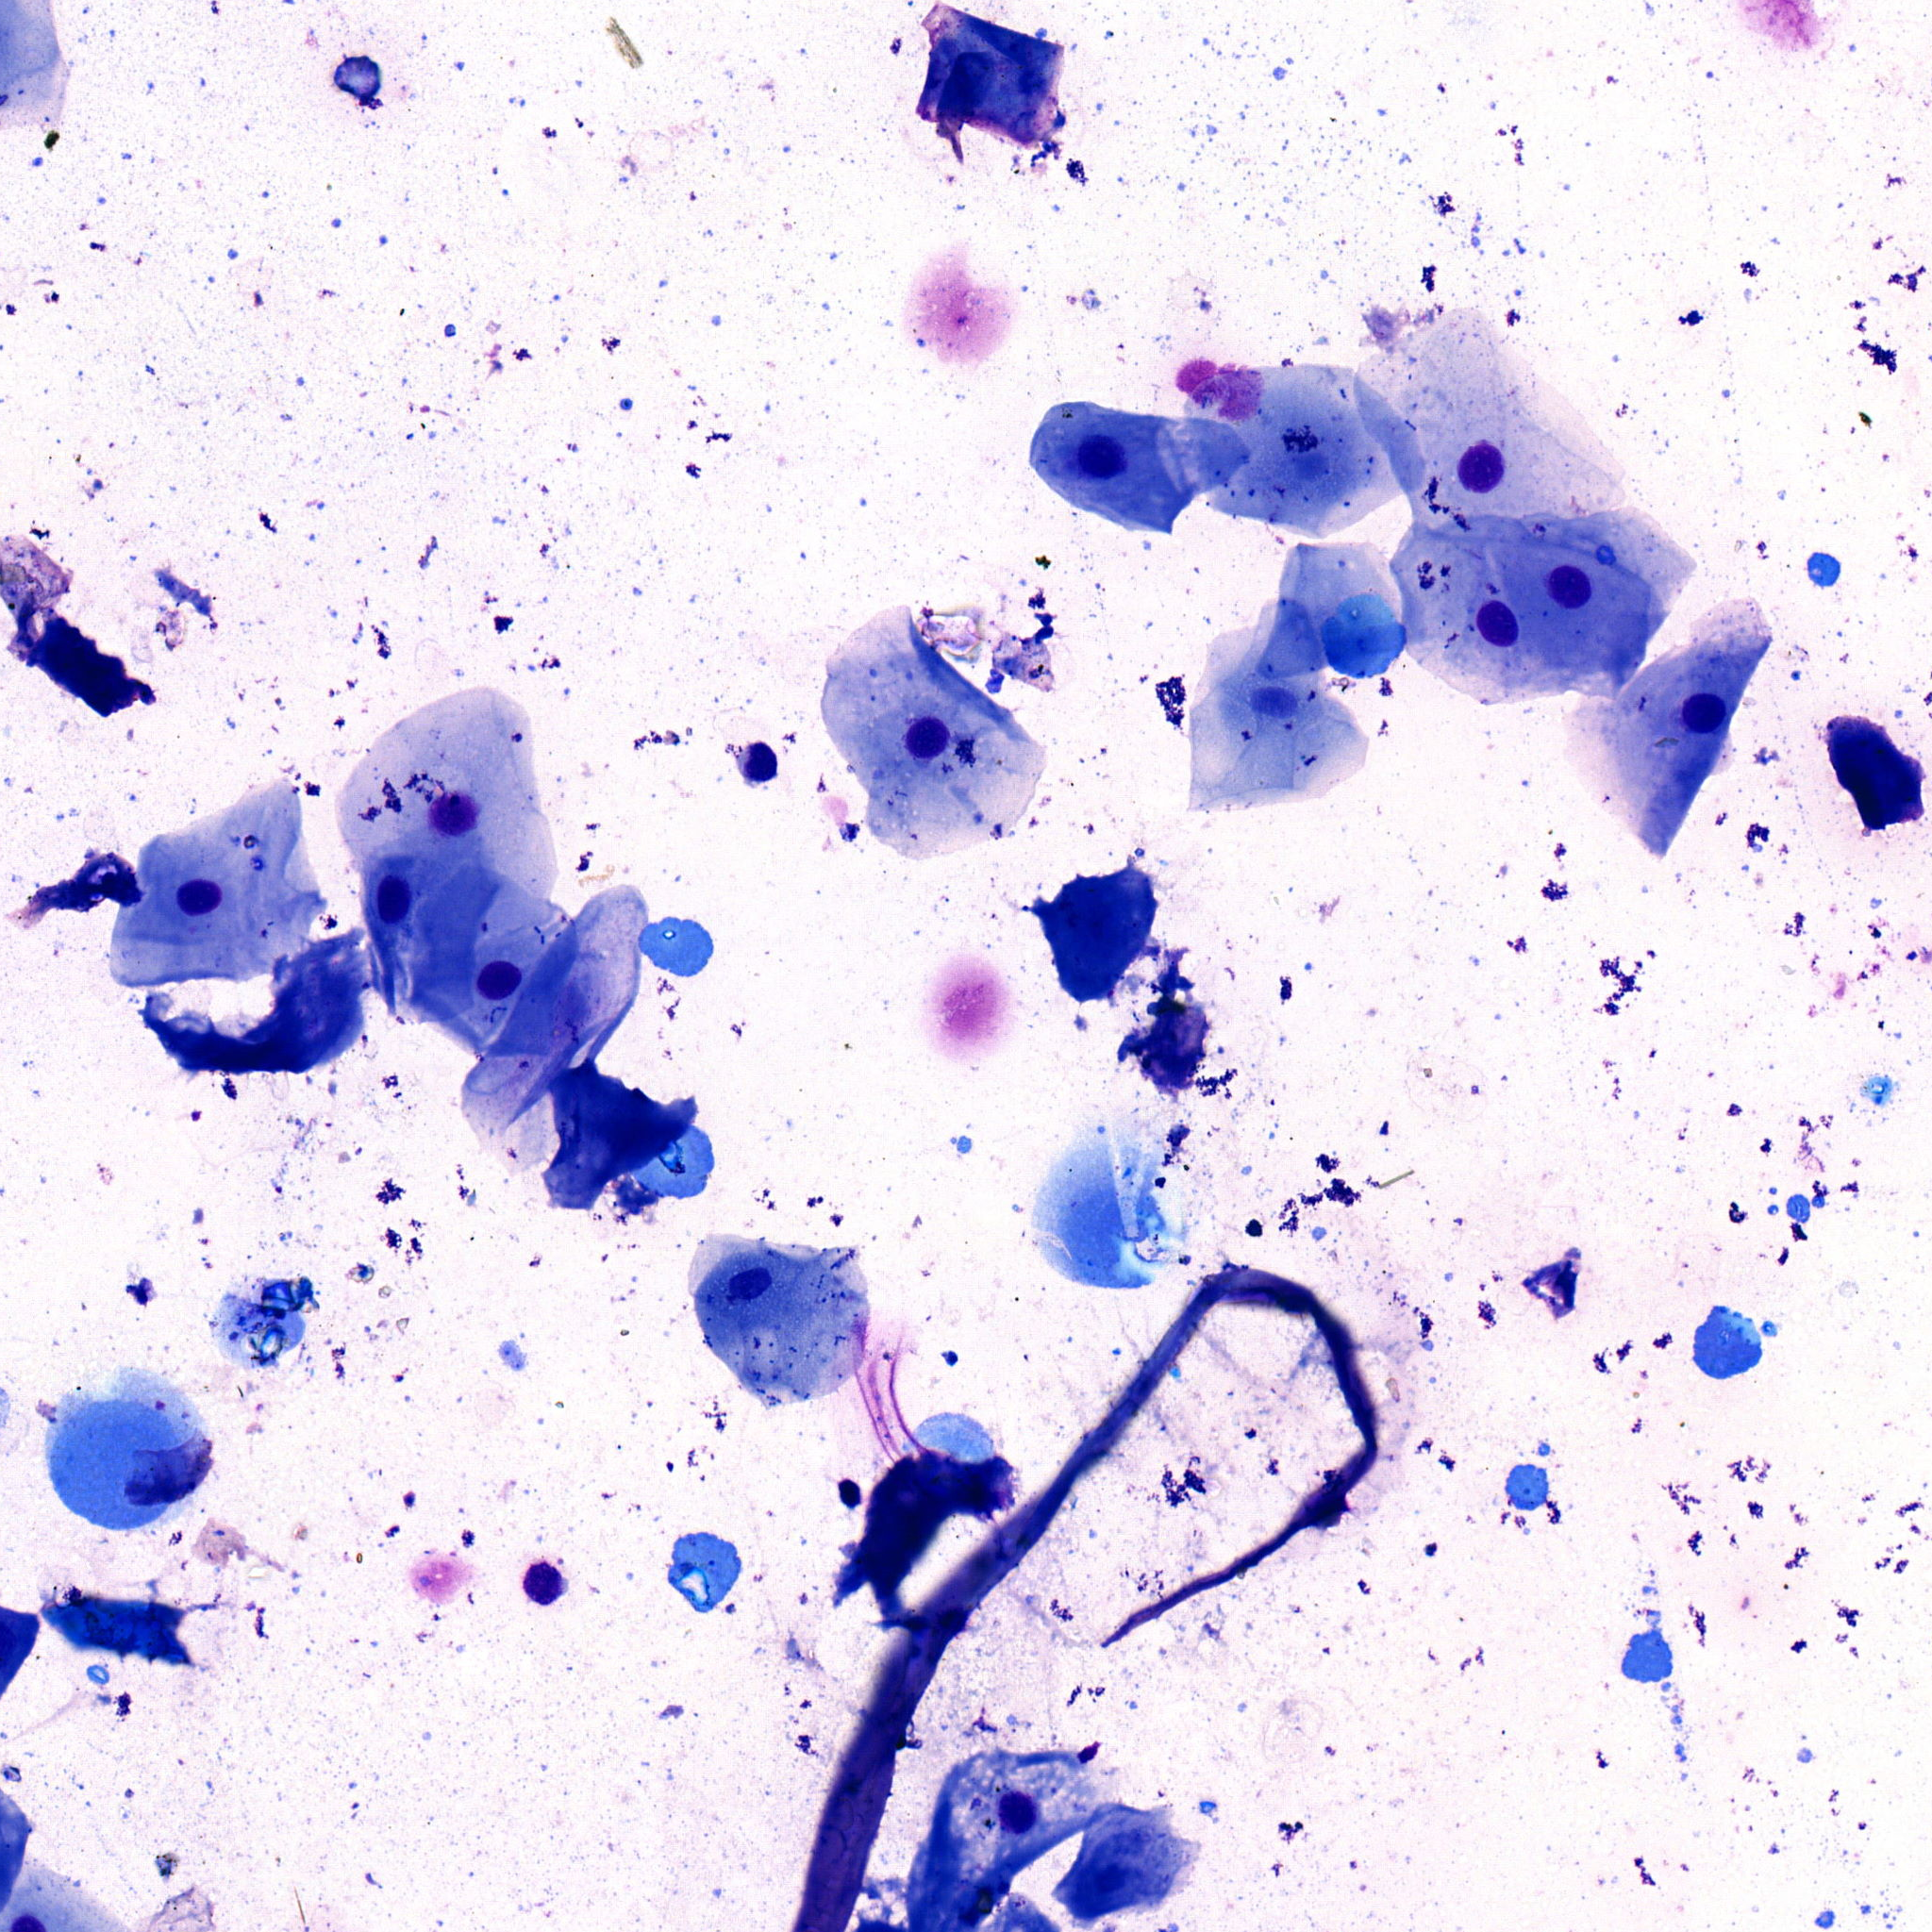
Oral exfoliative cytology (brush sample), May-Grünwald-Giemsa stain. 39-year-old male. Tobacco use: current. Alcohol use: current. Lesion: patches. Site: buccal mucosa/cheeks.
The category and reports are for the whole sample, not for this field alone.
Sample category I (scale I to IV): benign squamous cells without atypia.
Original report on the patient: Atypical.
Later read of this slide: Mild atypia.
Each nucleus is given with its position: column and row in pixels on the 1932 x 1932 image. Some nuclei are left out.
Nuclei: column 972, row 72; column 1102, row 457; column 1480, row 466; column 1568, row 587; column 1496, row 623; column 1272, row 702; column 1703, row 713; column 926, row 737; column 454, row 813; column 199, row 897; column 393, row 899; column 499, row 980; column 749, row 1284; column 1017, row 1812